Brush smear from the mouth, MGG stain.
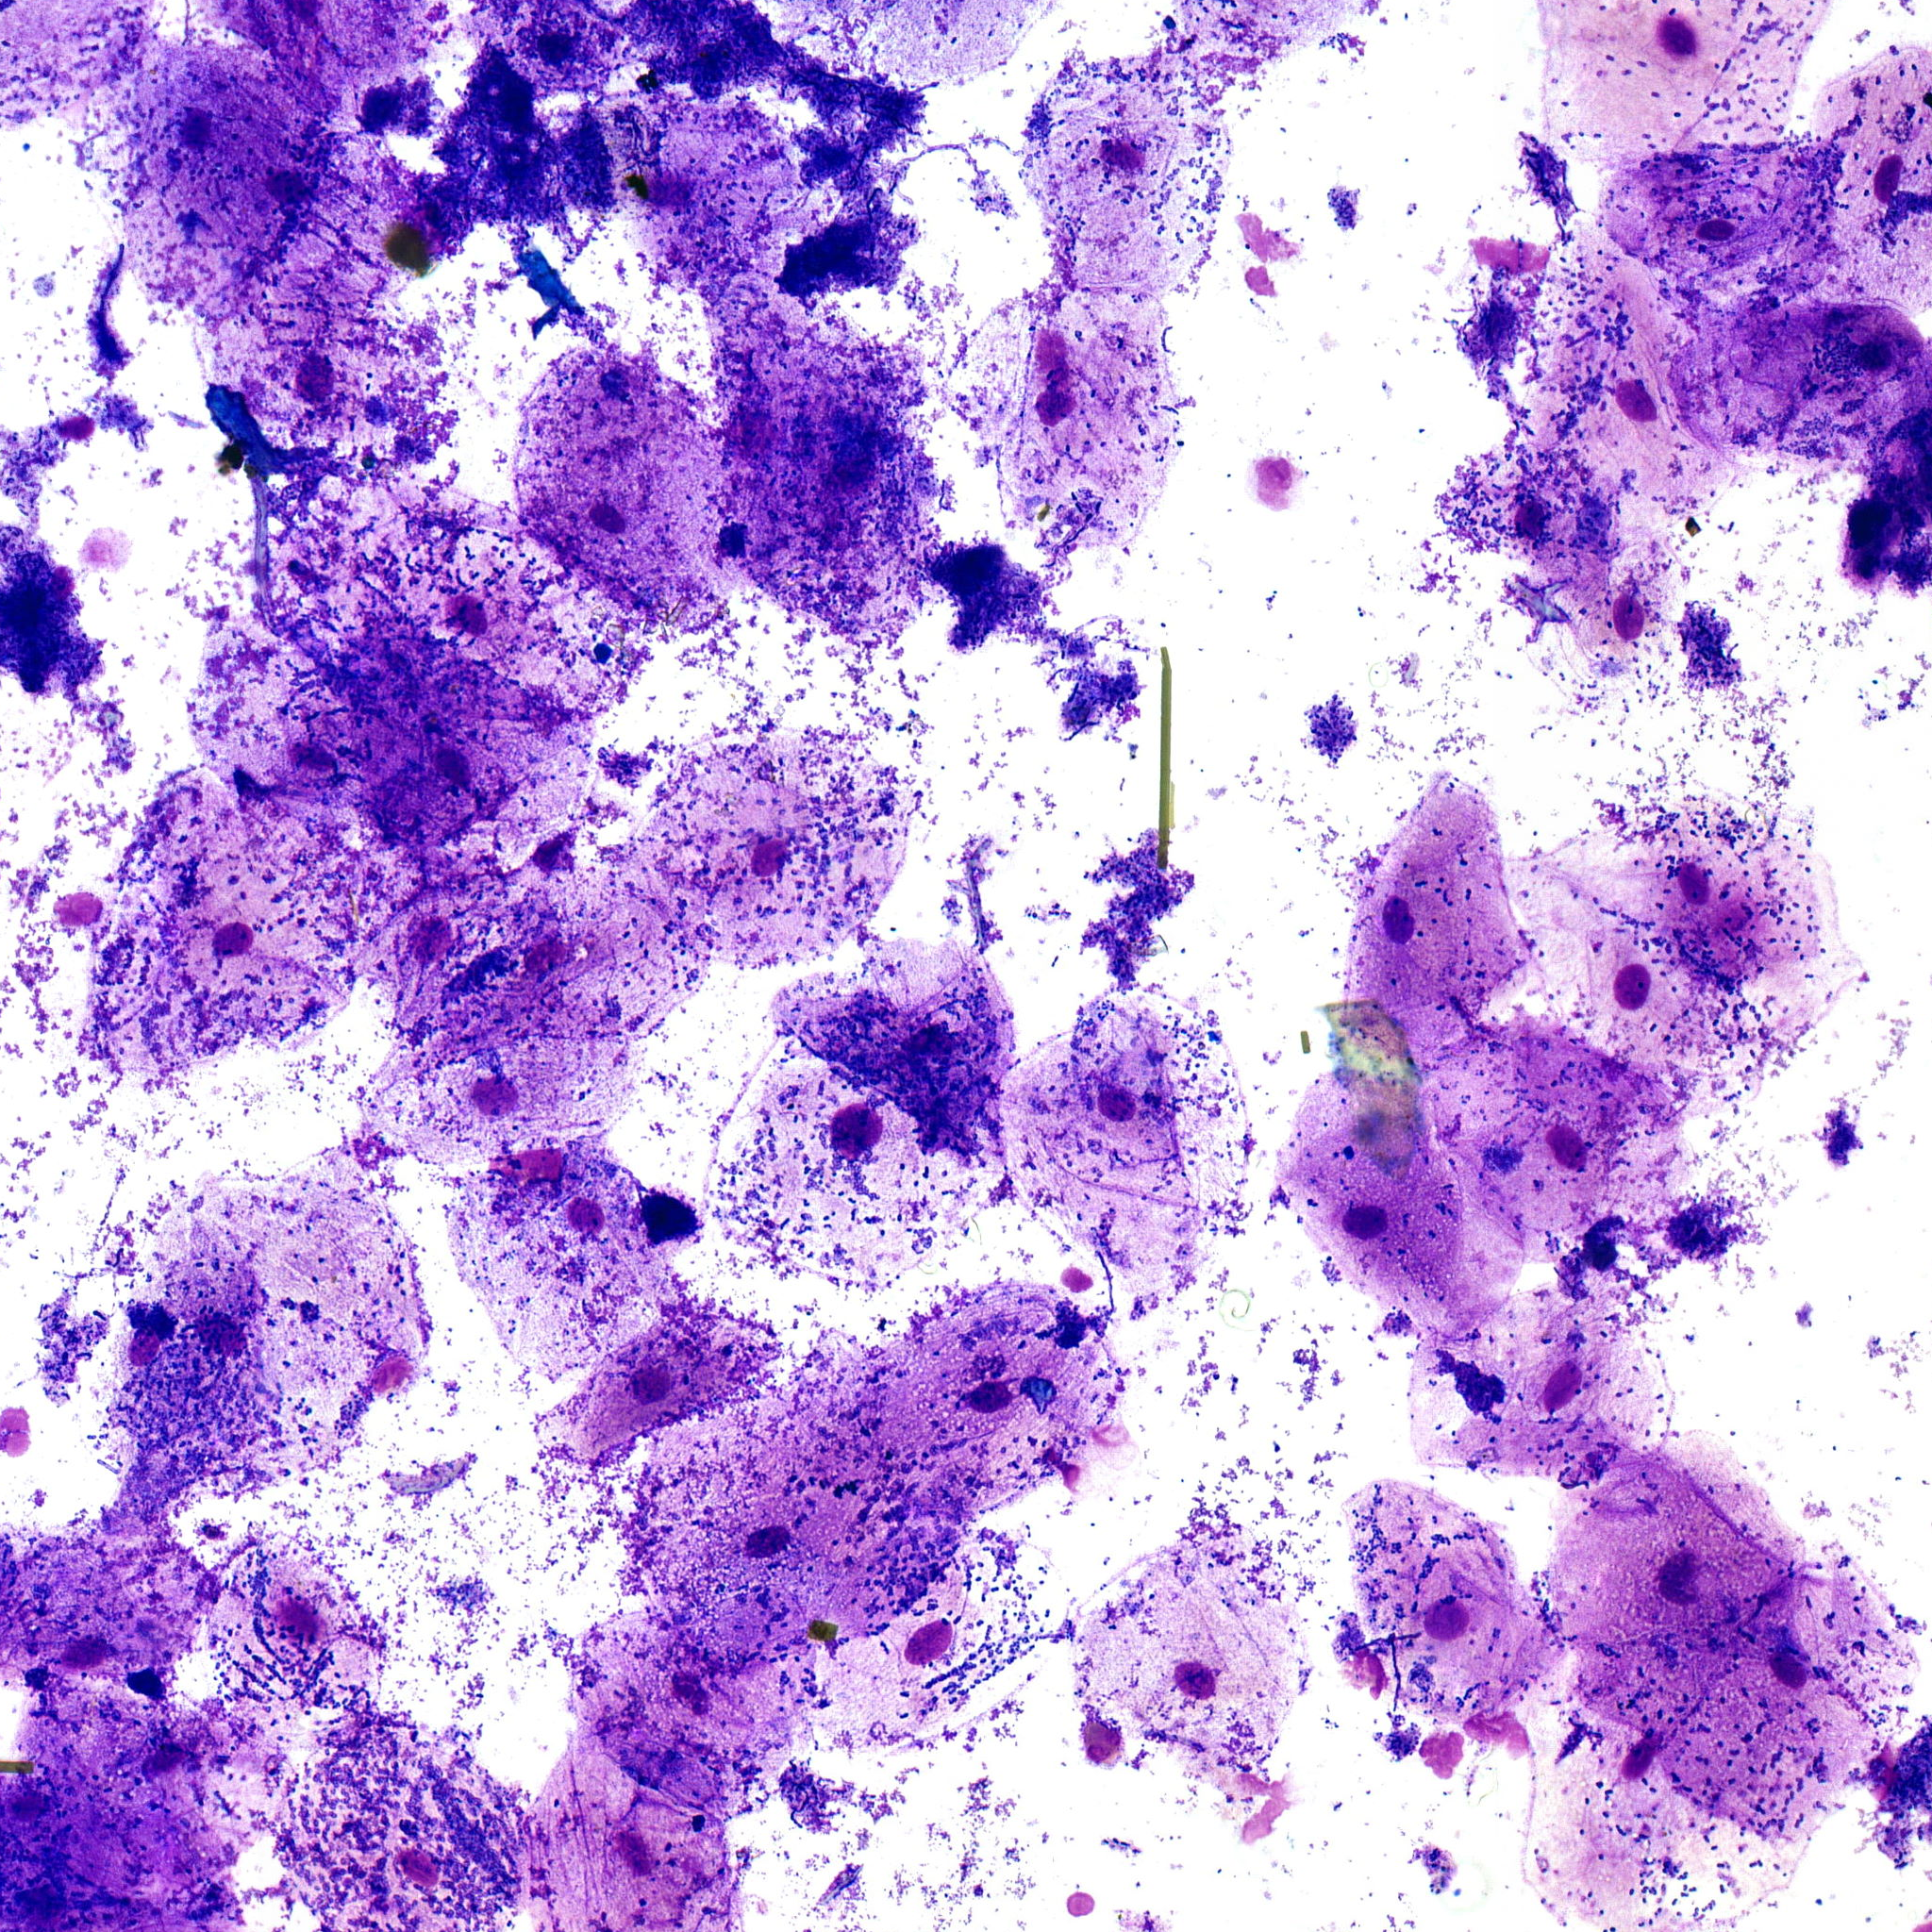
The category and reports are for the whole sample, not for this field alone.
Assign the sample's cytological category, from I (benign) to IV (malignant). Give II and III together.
Category I: benign squamous cells without atypia.
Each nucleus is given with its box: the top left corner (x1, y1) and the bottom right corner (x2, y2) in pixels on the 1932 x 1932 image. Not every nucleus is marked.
Nuclei: x1=1656, y1=9, x2=1698, y2=58; x1=537, y1=33, x2=576, y2=64; x1=182, y1=108, x2=212, y2=146; x1=1101, y1=142, x2=1142, y2=169; x1=1874, y1=153, x2=1902, y2=203; x1=1695, y1=220, x2=1733, y2=241; x1=1857, y1=342, x2=1891, y2=370; x1=296, y1=357, x2=334, y2=401; x1=1614, y1=381, x2=1657, y2=421; x1=1038, y1=391, x2=1074, y2=425; x1=588, y1=500, x2=625, y2=534; x1=448, y1=595, x2=488, y2=638; x1=1613, y1=594, x2=1644, y2=640; x1=751, y1=841, x2=787, y2=876; x1=1678, y1=861, x2=1708, y2=905; x1=1381, y1=896, x2=1414, y2=944; x1=211, y1=921, x2=254, y2=958; x1=415, y1=917, x2=452, y2=962; x1=1613, y1=963, x2=1651, y2=1009; x1=475, y1=1075, x2=517, y2=1119; x1=1097, y1=1090, x2=1136, y2=1122; x1=834, y1=1106, x2=883, y2=1157; x1=1545, y1=1124, x2=1587, y2=1171; x1=567, y1=1198, x2=605, y2=1236; x1=1341, y1=1204, x2=1388, y2=1240; x1=633, y1=1368, x2=672, y2=1403; x1=1540, y1=1359, x2=1582, y2=1415; x1=968, y1=1383, x2=1010, y2=1412; x1=743, y1=1524, x2=791, y2=1558; x1=1424, y1=1595, x2=1471, y2=1641; x1=283, y1=1601, x2=317, y2=1640; x1=905, y1=1618, x2=952, y2=1665; x1=62, y1=1638, x2=107, y2=1663; x1=1769, y1=1650, x2=1809, y2=1689; x1=1174, y1=1661, x2=1213, y2=1698; x1=396, y1=1850, x2=439, y2=1887
Patient's initial cytology report: Normal.
Review of this slide: NILM.